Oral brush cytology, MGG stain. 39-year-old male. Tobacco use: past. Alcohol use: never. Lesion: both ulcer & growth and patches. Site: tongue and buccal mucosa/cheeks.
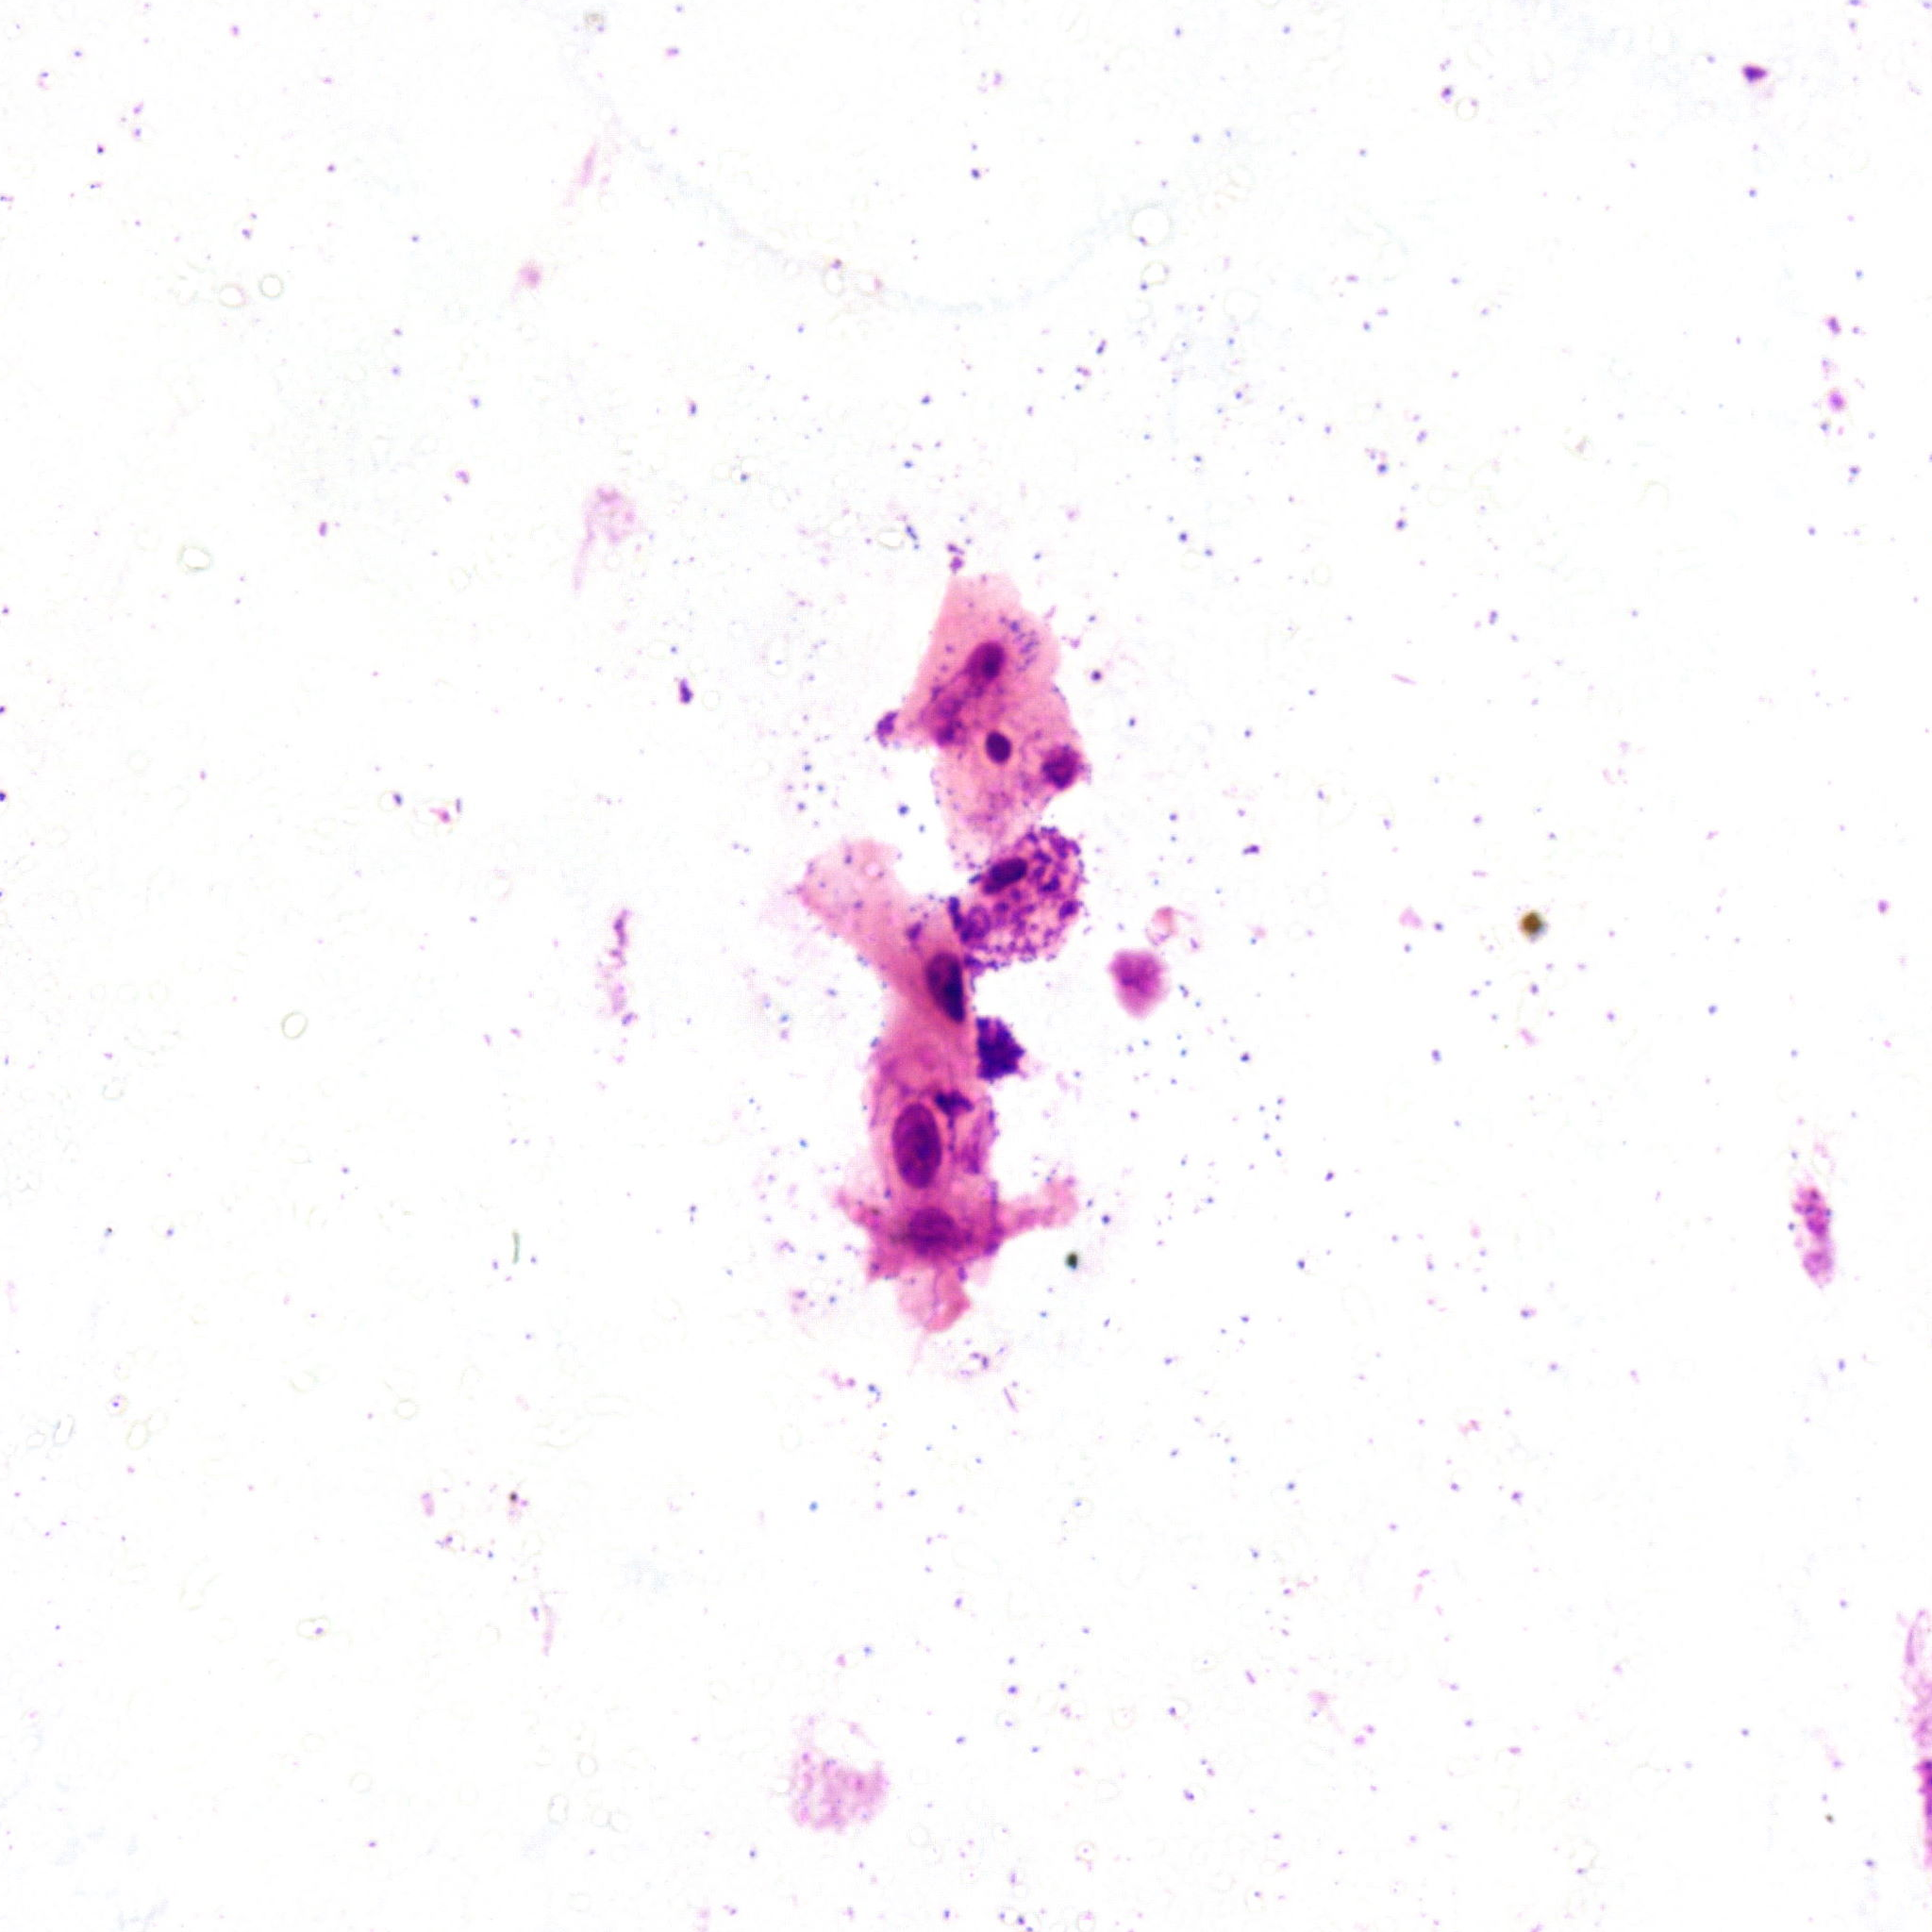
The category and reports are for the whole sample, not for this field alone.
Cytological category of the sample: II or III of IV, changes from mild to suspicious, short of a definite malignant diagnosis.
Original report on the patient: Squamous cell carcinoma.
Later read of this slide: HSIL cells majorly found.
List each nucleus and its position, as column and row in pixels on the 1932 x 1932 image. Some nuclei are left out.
Nuclei: column 985, row 664; column 998, row 748; column 1008, row 871; column 944, row 985; column 915, row 1143; column 939, row 1232